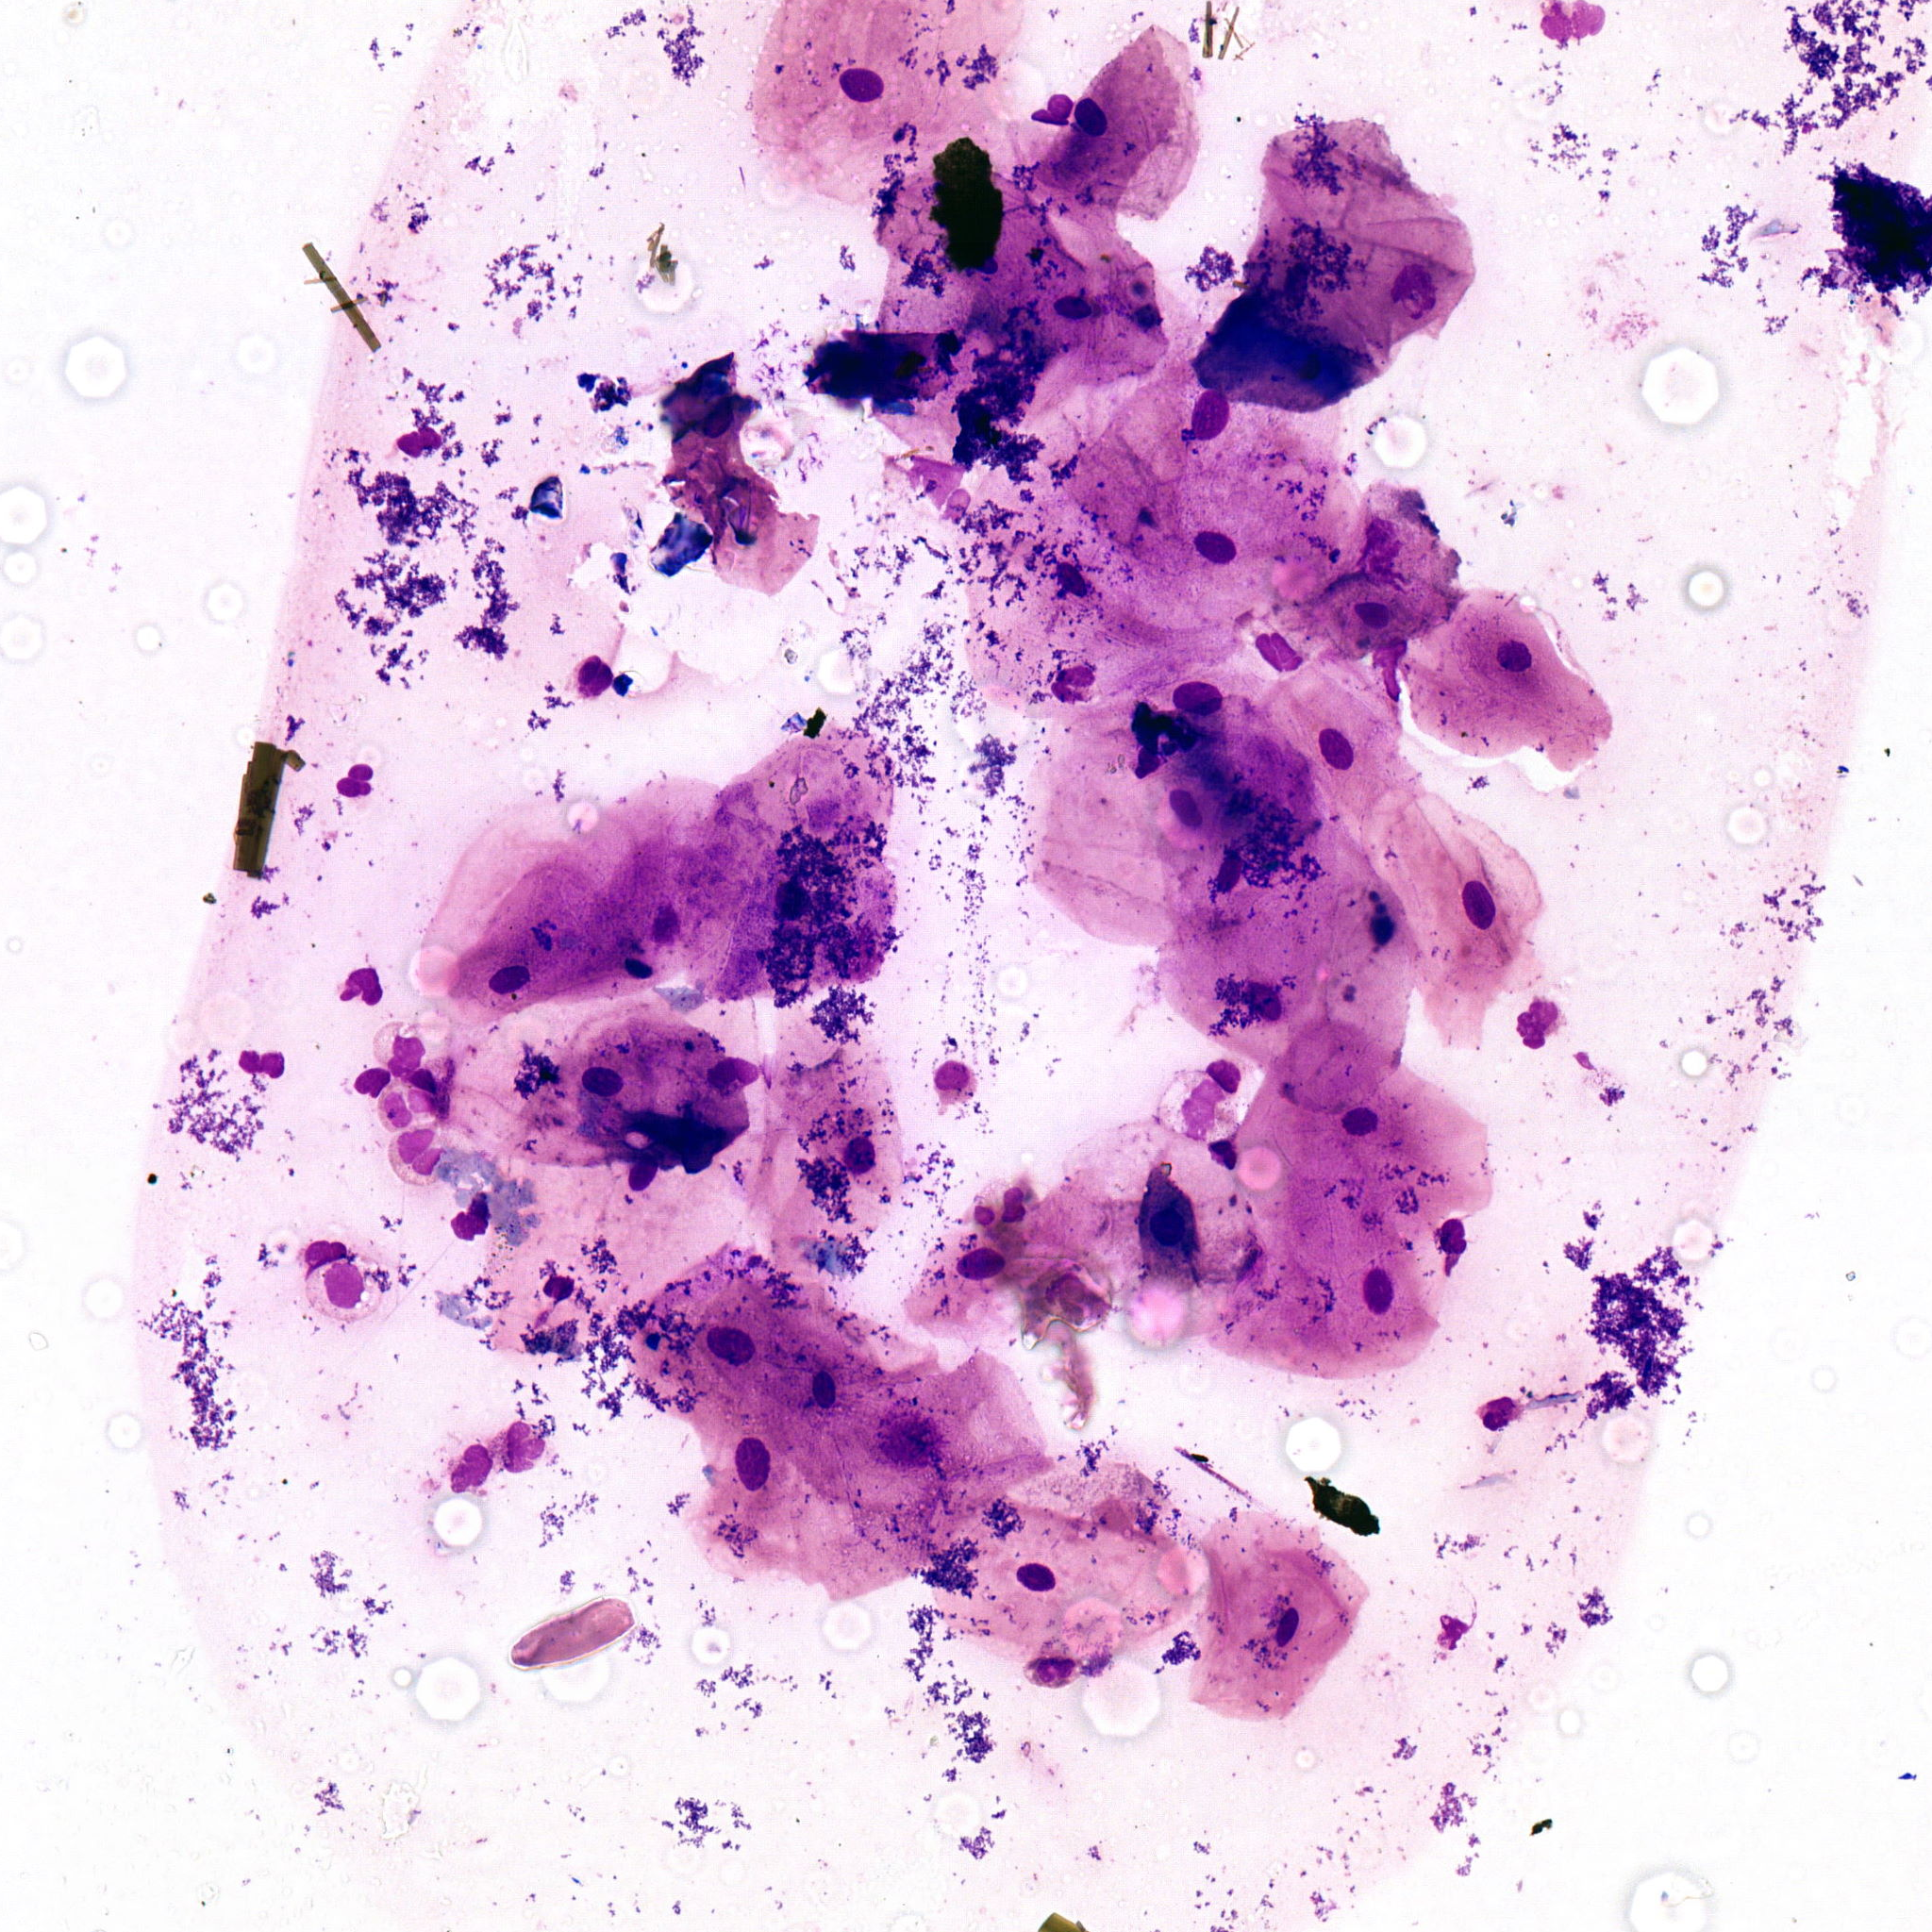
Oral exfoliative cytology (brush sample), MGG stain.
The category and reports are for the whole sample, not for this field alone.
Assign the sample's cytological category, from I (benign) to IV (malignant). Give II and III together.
Category I: normal or benign squamous epithelial cells, no cytological atypia.
Original report on the patient: Normal.
Later read of this slide: NILM.
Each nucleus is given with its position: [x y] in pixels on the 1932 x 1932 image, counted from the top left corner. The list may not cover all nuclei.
Nuclei: [861 84]; [1090 117]; [1413 287]; [1072 308]; [1208 413]; [1214 547]; [1372 615]; [1513 656]; [1198 698]; [1335 748]; [1185 808]; [792 901]; [1478 904]; [509 979]; [602 1081]; [1359 1121]; [858 1155]; [981 1263]; [1378 1291]; [730 1346]; [823 1389]; [752 1464]; [1035 1577]; [1287 1626]